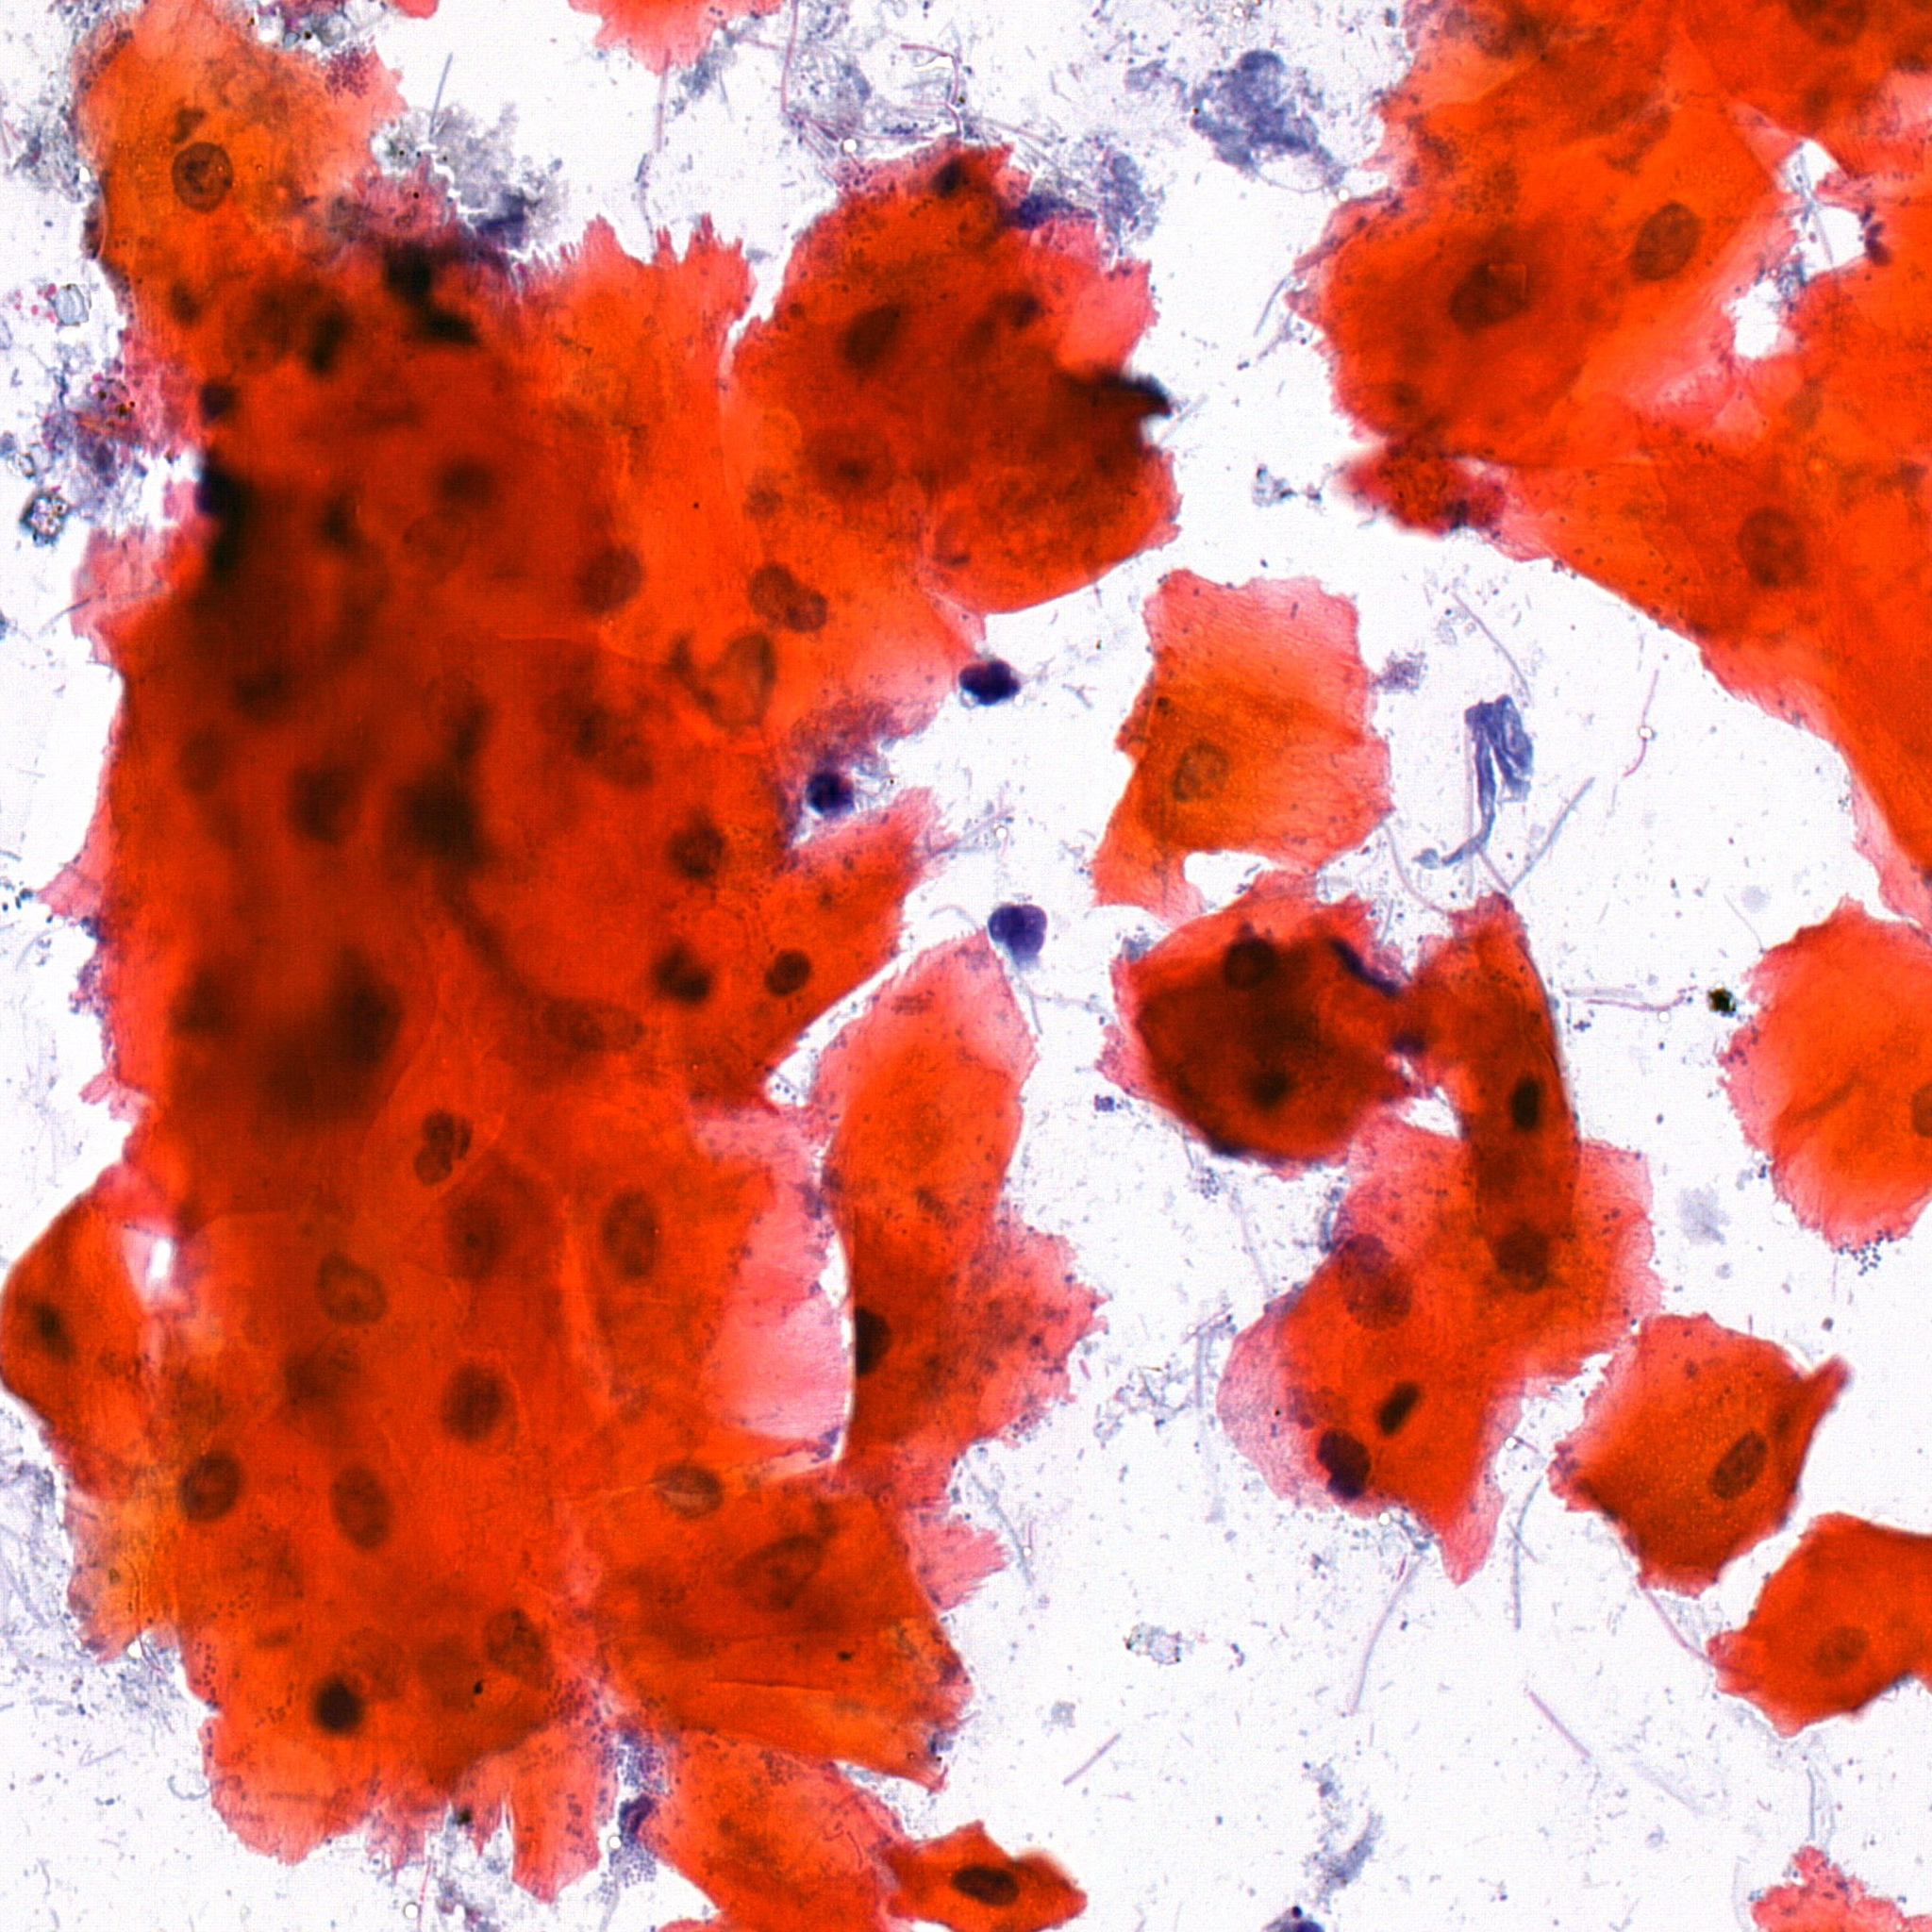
Cells brushed from the oral mucosa, Pap stain.
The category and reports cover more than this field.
The sample was graded category II or III on a scale from I to IV: changes from mild to suspicious, short of a definite malignant diagnosis.
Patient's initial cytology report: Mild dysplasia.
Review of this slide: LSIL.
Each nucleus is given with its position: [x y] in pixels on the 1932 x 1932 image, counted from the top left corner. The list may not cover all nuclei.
Nuclei: [1830 21]; [200 176]; [1666 241]; [1775 547]; [610 579]; [1922 1112]; [629 1233]; [478 1239]; [1521 1260]; [1372 1281]; [353 1284]; [471 1403]; [1739 1465]; [209 1488]; [689 1492]; [362 1507]; [519 1648]; [1844 1652]